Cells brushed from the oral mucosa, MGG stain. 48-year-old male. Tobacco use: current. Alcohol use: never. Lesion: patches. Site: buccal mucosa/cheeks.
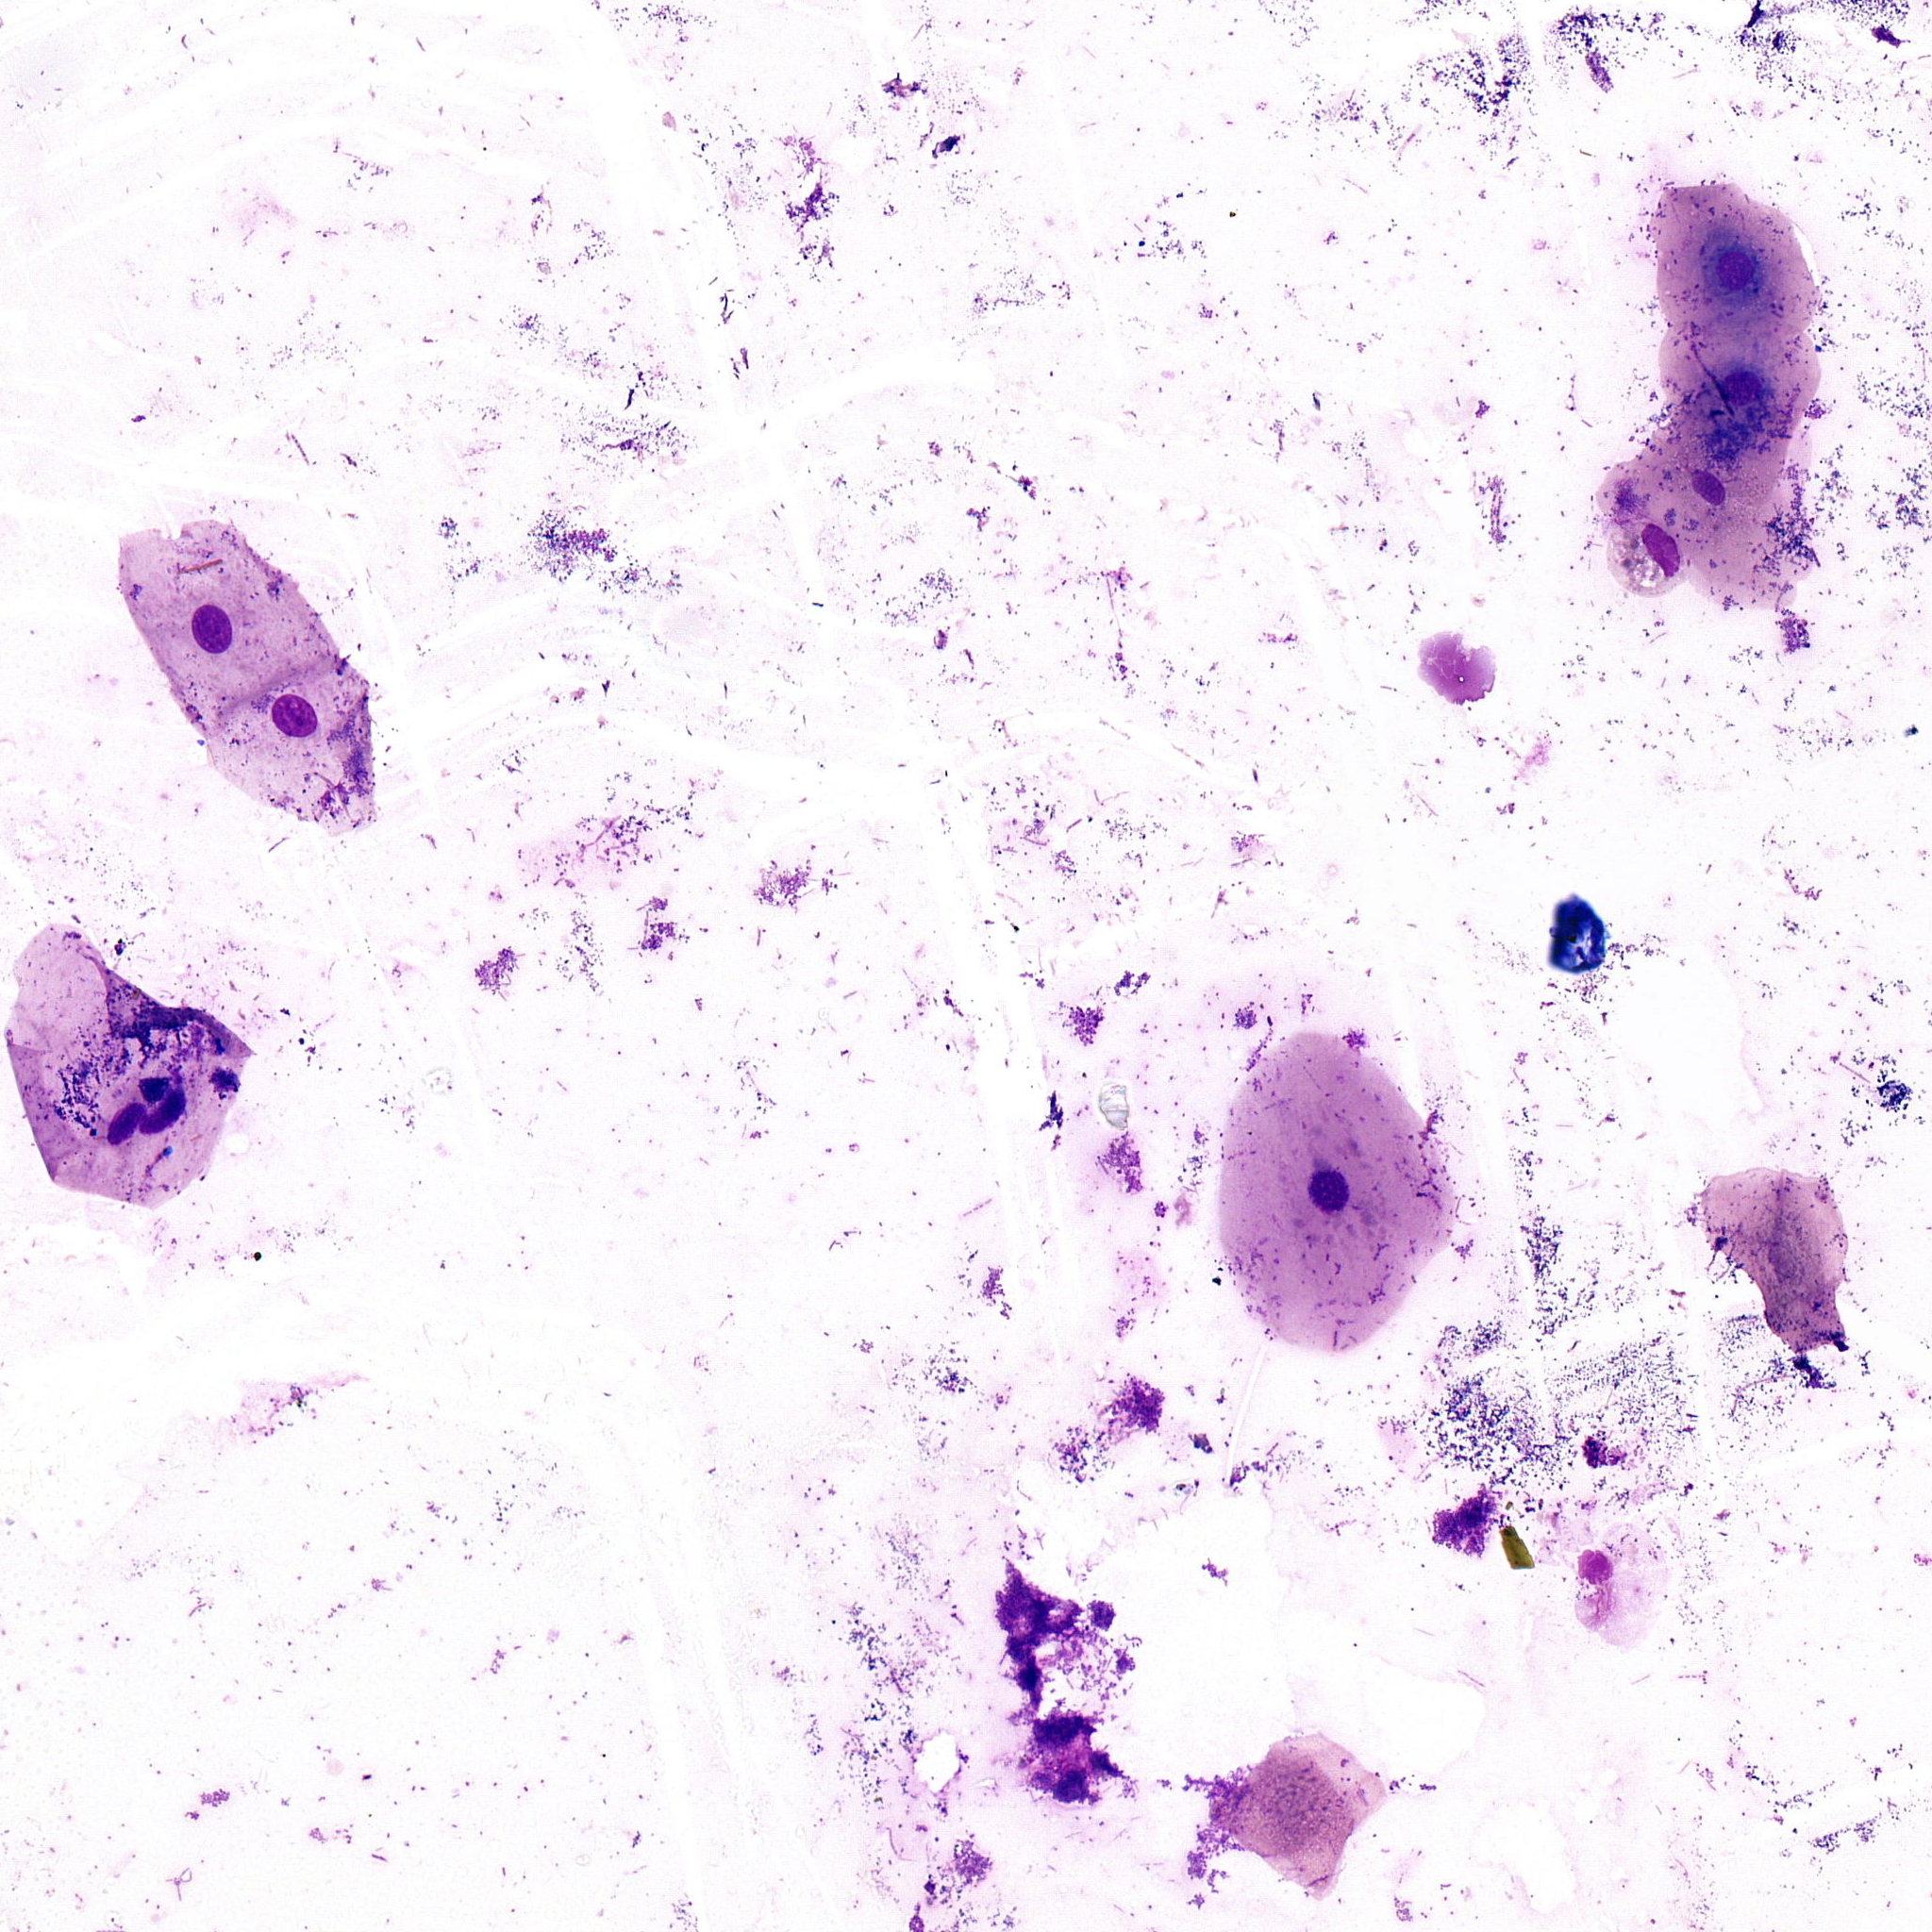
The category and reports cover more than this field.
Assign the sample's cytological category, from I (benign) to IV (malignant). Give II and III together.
Category I: normal or benign squamous epithelial cells, no cytological atypia.
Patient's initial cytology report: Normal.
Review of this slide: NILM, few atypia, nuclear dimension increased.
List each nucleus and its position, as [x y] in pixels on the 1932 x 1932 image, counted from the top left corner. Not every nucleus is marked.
Nuclei: [1735 269]; [1740 387]; [1708 488]; [211 628]; [293 715]; [161 1113]; [126 1124]; [1328 1190]